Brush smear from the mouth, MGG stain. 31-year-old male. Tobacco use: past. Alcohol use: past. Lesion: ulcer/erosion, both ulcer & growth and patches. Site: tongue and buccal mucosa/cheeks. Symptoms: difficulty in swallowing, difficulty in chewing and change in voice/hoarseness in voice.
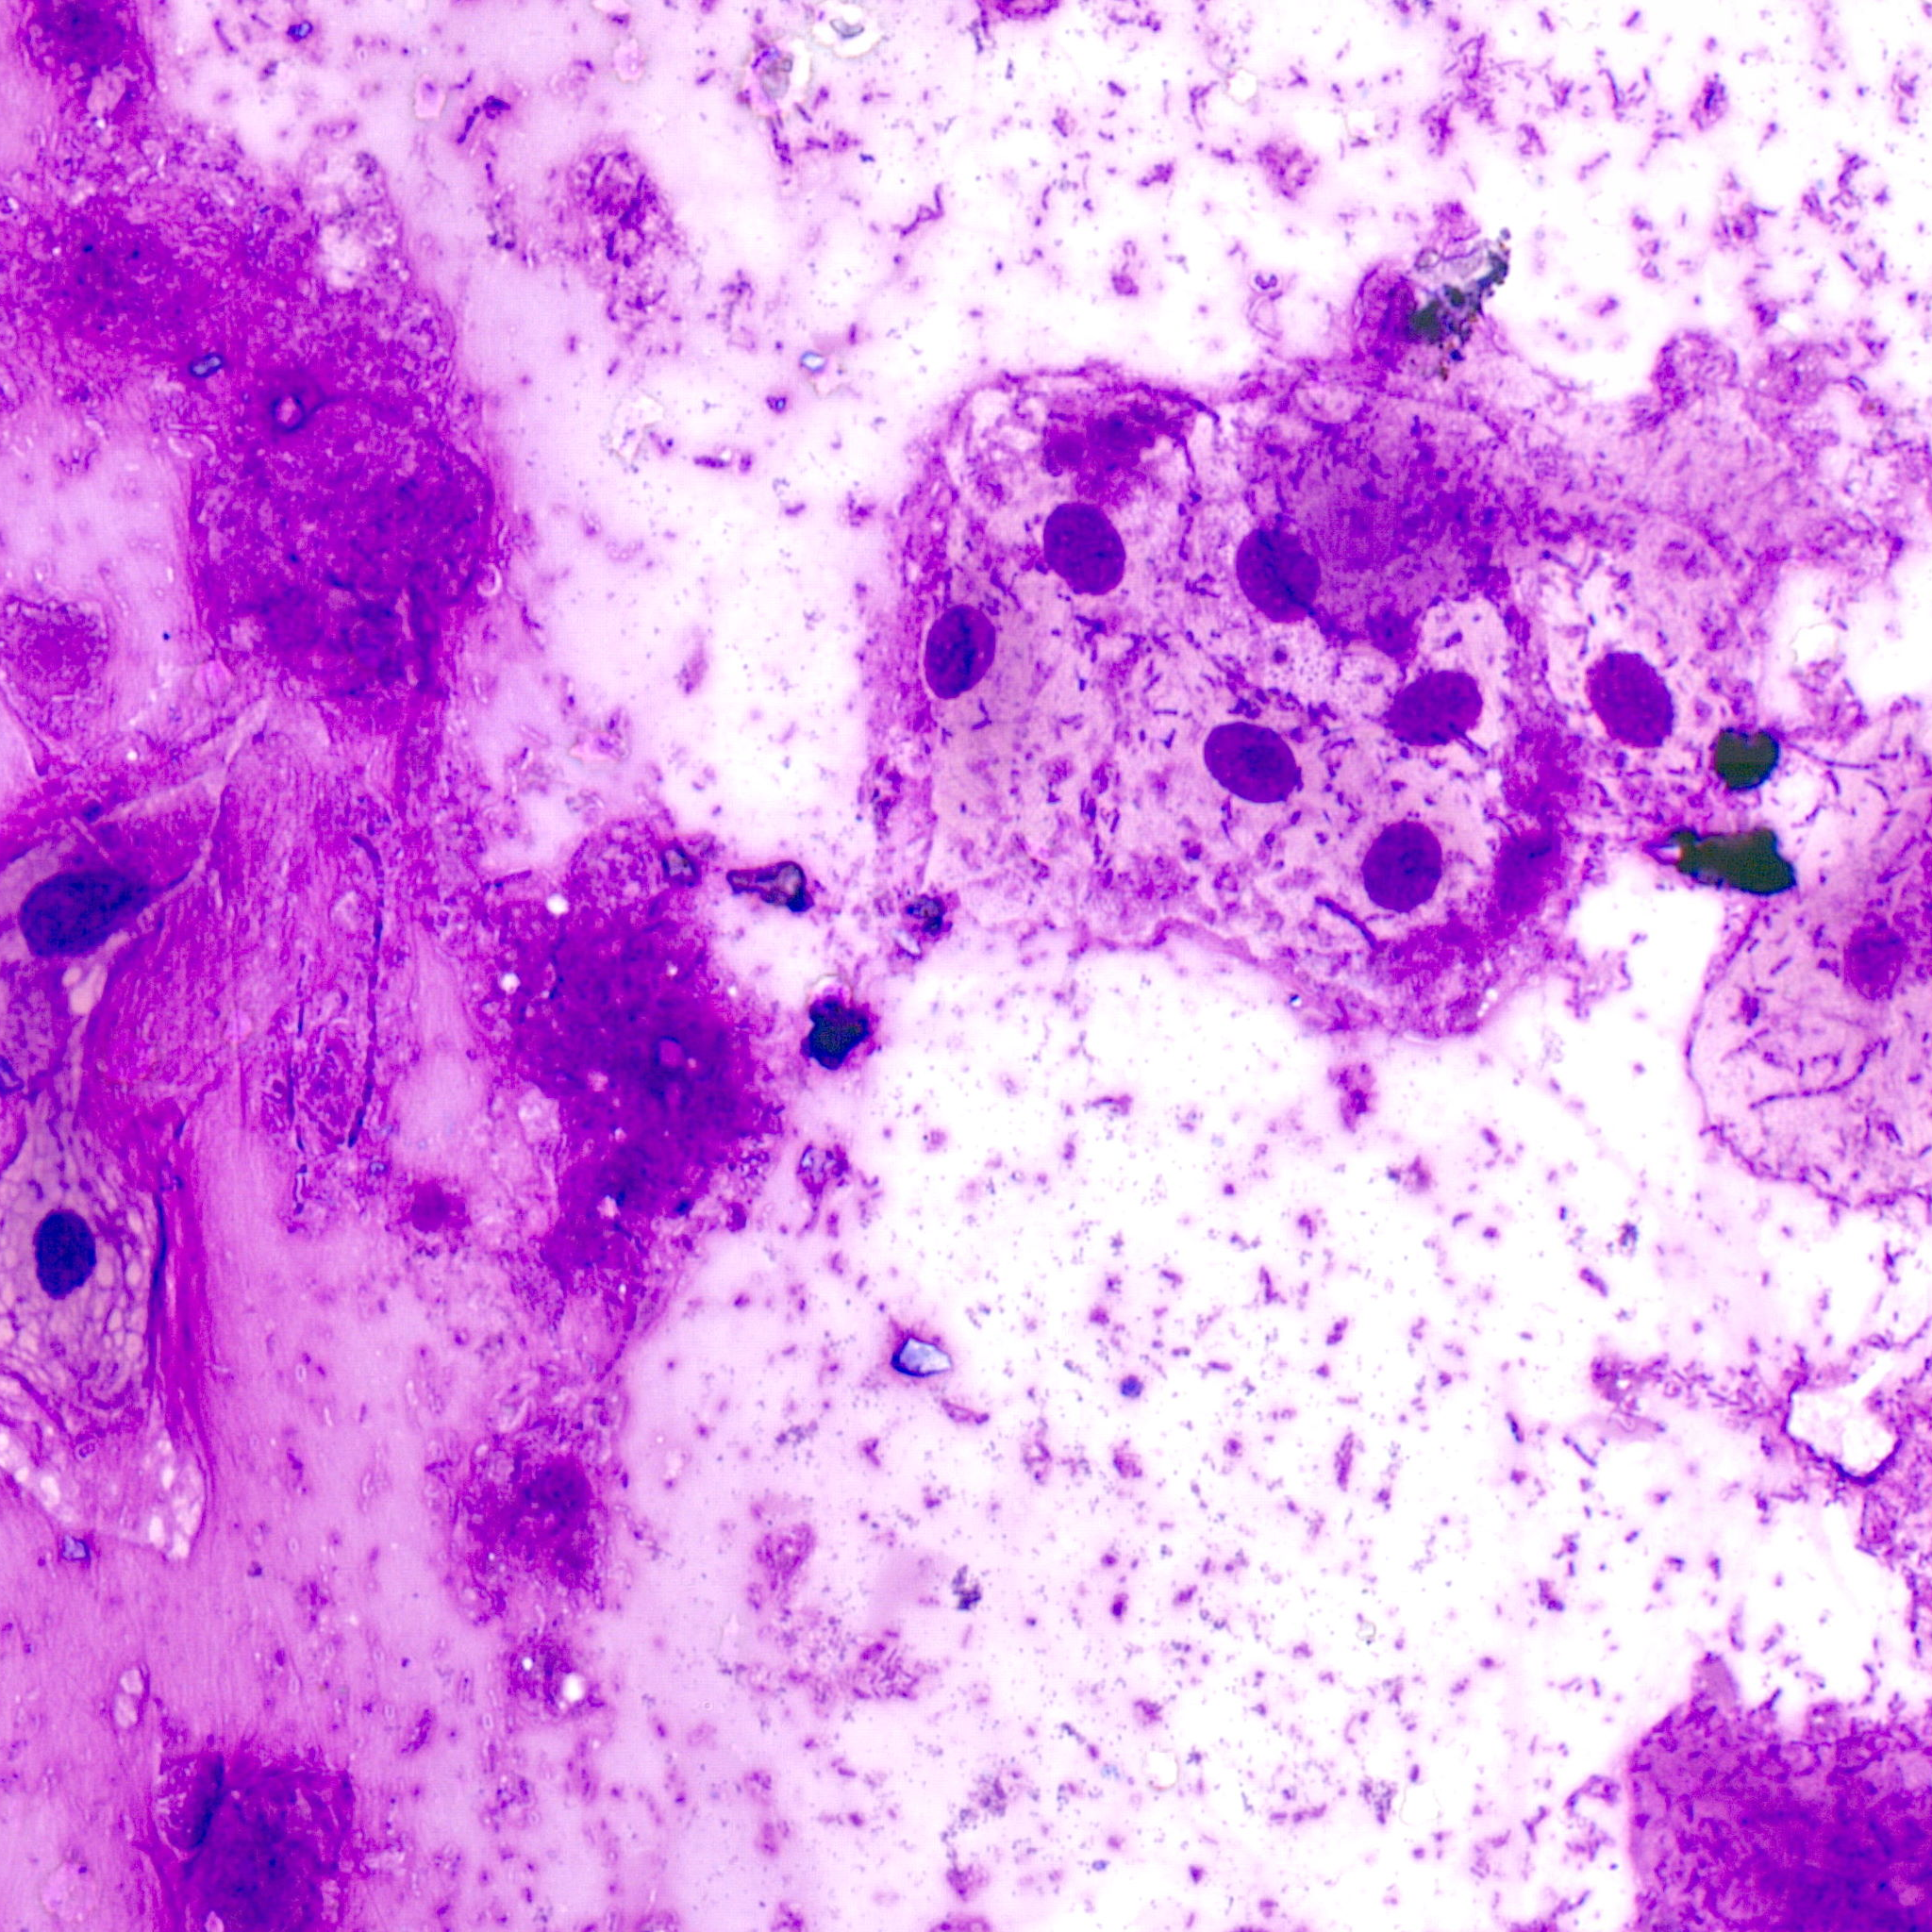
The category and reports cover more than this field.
Cytological category of the sample: II or III of IV, mild changes up to atypical or suspicious cells, not definitely malignant.
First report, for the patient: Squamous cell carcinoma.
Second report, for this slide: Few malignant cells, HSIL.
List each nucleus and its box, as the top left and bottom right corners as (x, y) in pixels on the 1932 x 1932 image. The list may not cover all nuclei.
Nuclei: (480, 95), (511, 121); (1045, 502), (1126, 597); (1235, 531), (1324, 623); (924, 604), (995, 698); (1589, 653), (1673, 748); (1392, 671), (1484, 746); (1204, 724), (1296, 804); (1362, 820), (1442, 912); (23, 871), (150, 962); (1847, 927), (1904, 1002); (33, 1210), (96, 1299)